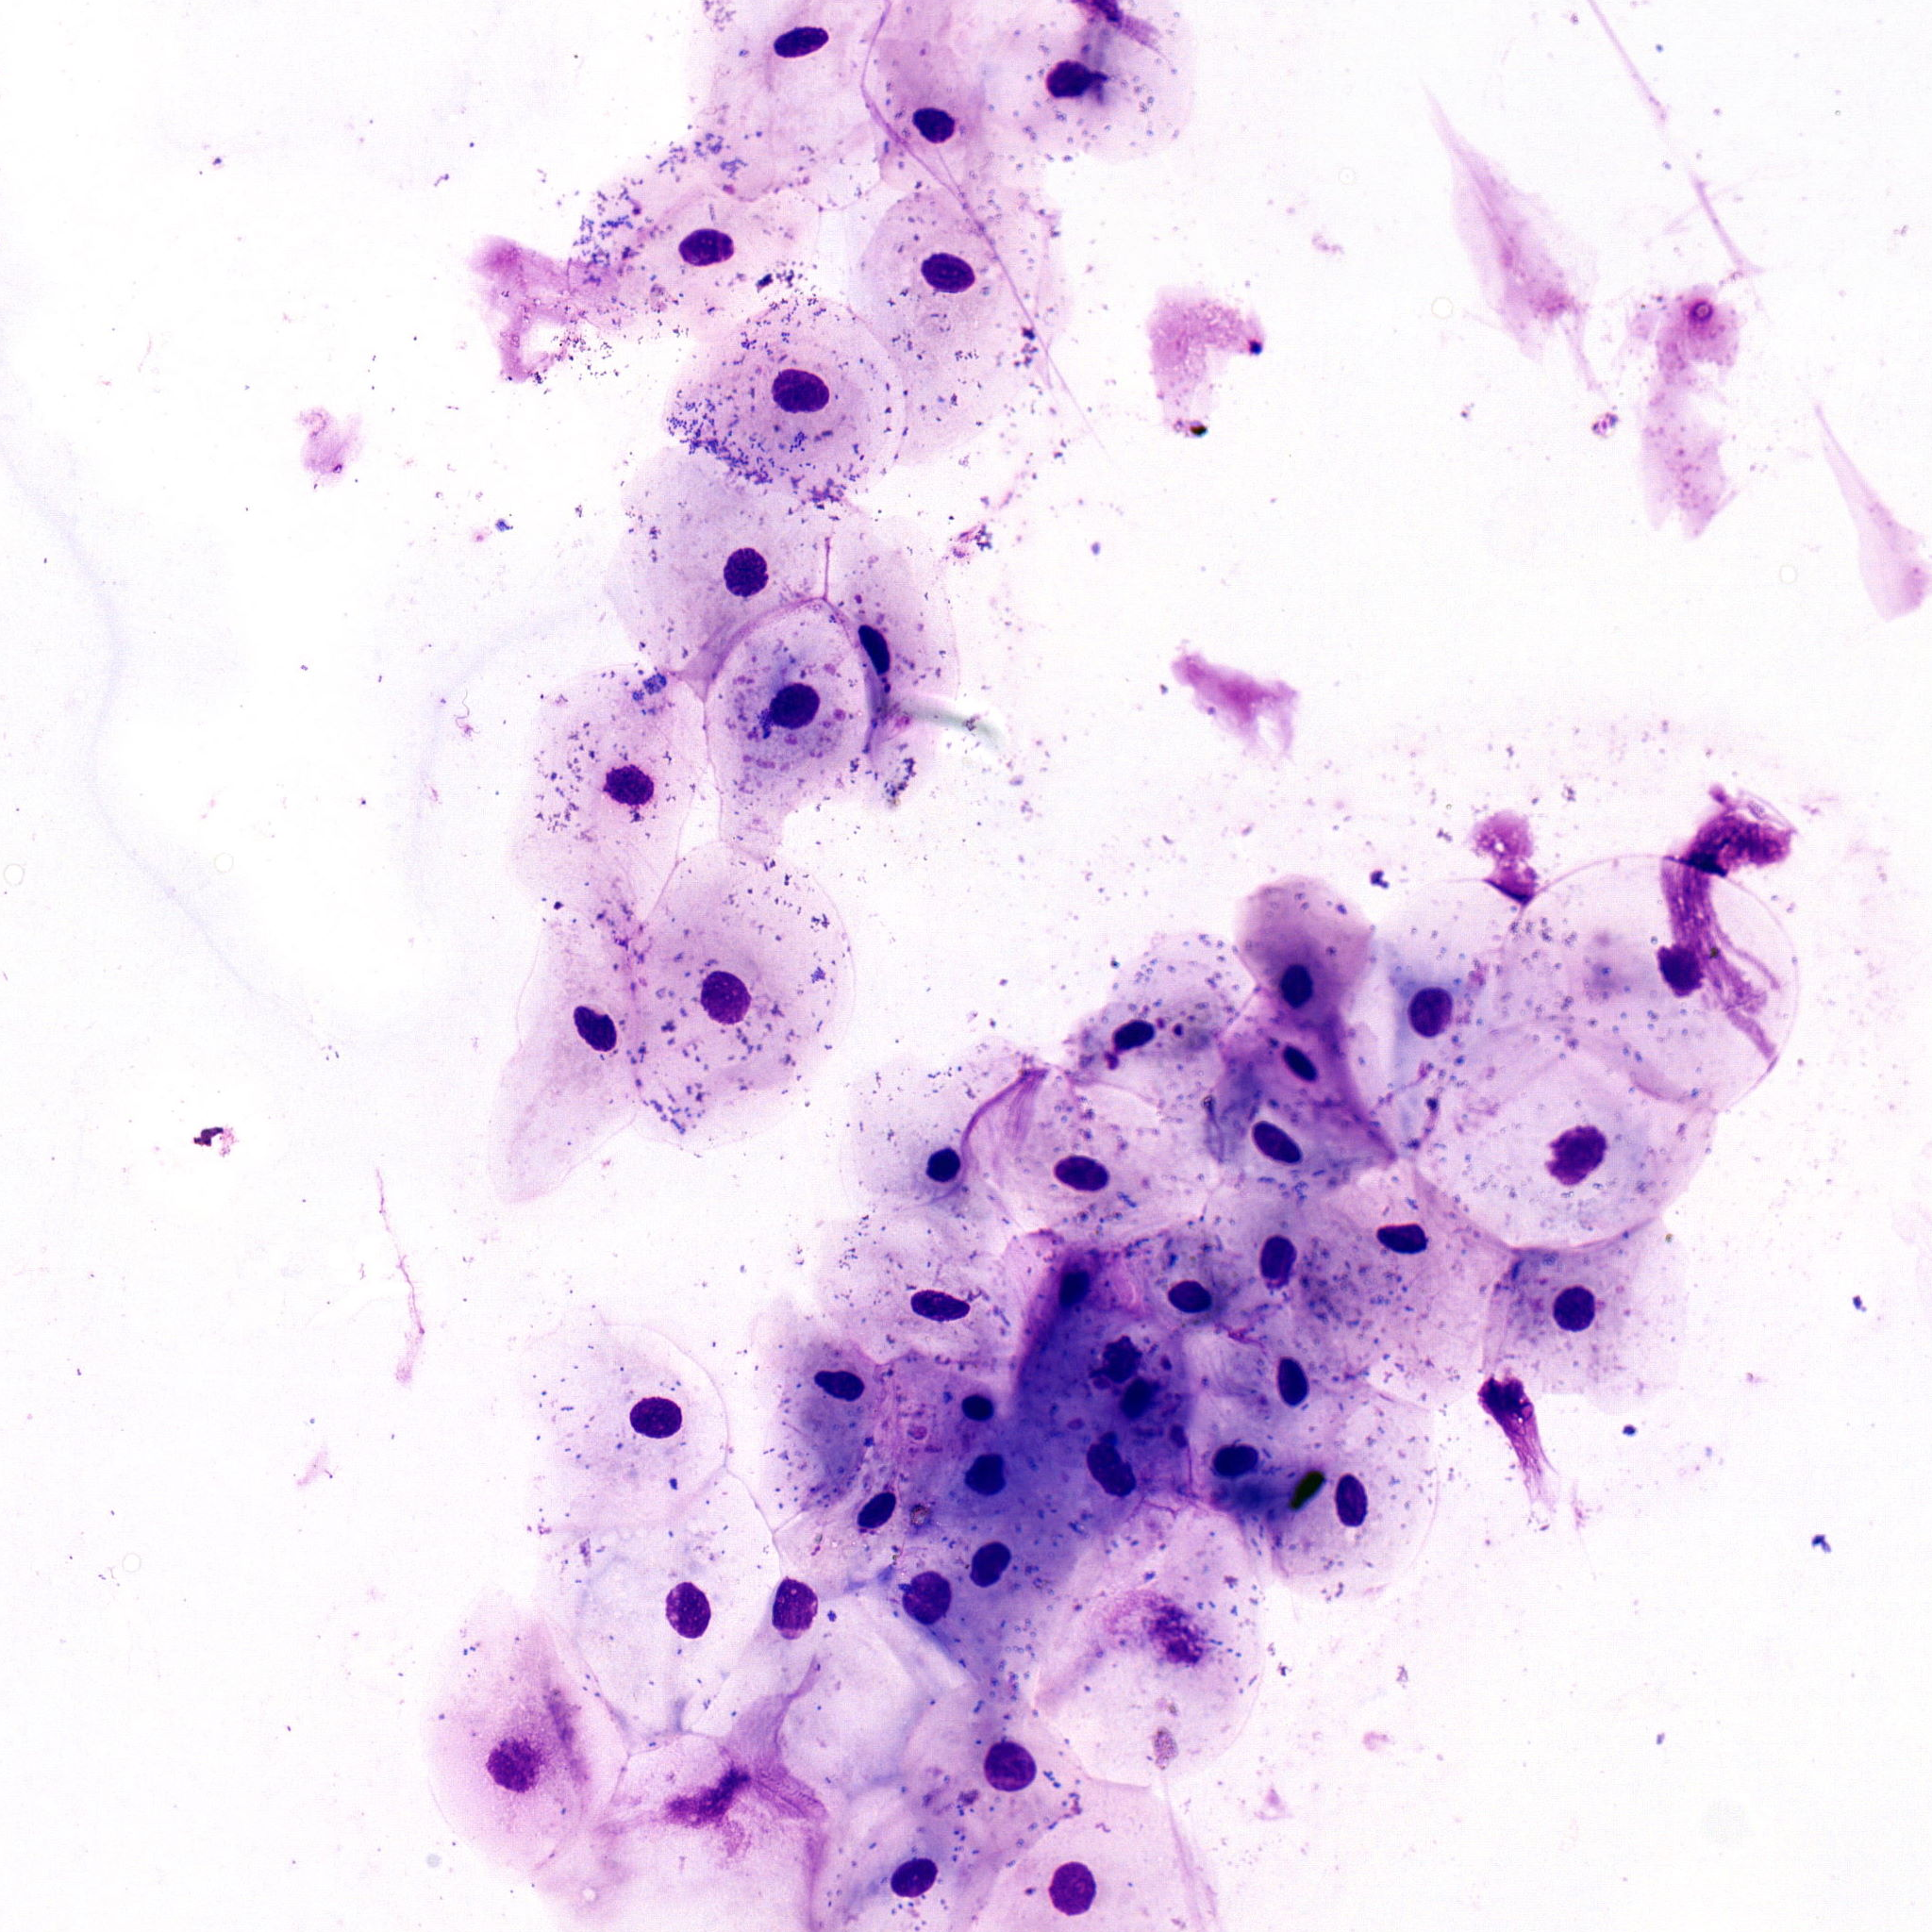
Cells brushed from the oral mucosa, MGG stain.
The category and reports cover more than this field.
Sample category I (scale I to IV): normal or benign squamous epithelial cells, no cytological atypia.
Original report on the patient: Normal.
Later read of this slide: Normal.
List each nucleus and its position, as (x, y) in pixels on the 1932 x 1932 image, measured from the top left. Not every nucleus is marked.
Nuclei: (801, 42); (1075, 79); (934, 125); (706, 247); (948, 273); (800, 391); (745, 572); (874, 650); (791, 706); (628, 786); (1680, 970); (1296, 986); (725, 998); (1430, 1012); (595, 1029); (1133, 1040); (1299, 1063); (1276, 1142); (1576, 1155); (943, 1165); (1081, 1173); (1402, 1238); (1278, 1261); (1075, 1287); (1190, 1297); (940, 1305); (1574, 1309); (1118, 1360); (1292, 1382); (839, 1385); (1139, 1398); (978, 1408); (656, 1417); (1235, 1460); (1111, 1465); (985, 1474); (1351, 1500); (876, 1510); (990, 1564); (926, 1598); (795, 1608); (687, 1611); (1009, 1765); (515, 1766); (913, 1878); (1072, 1888)